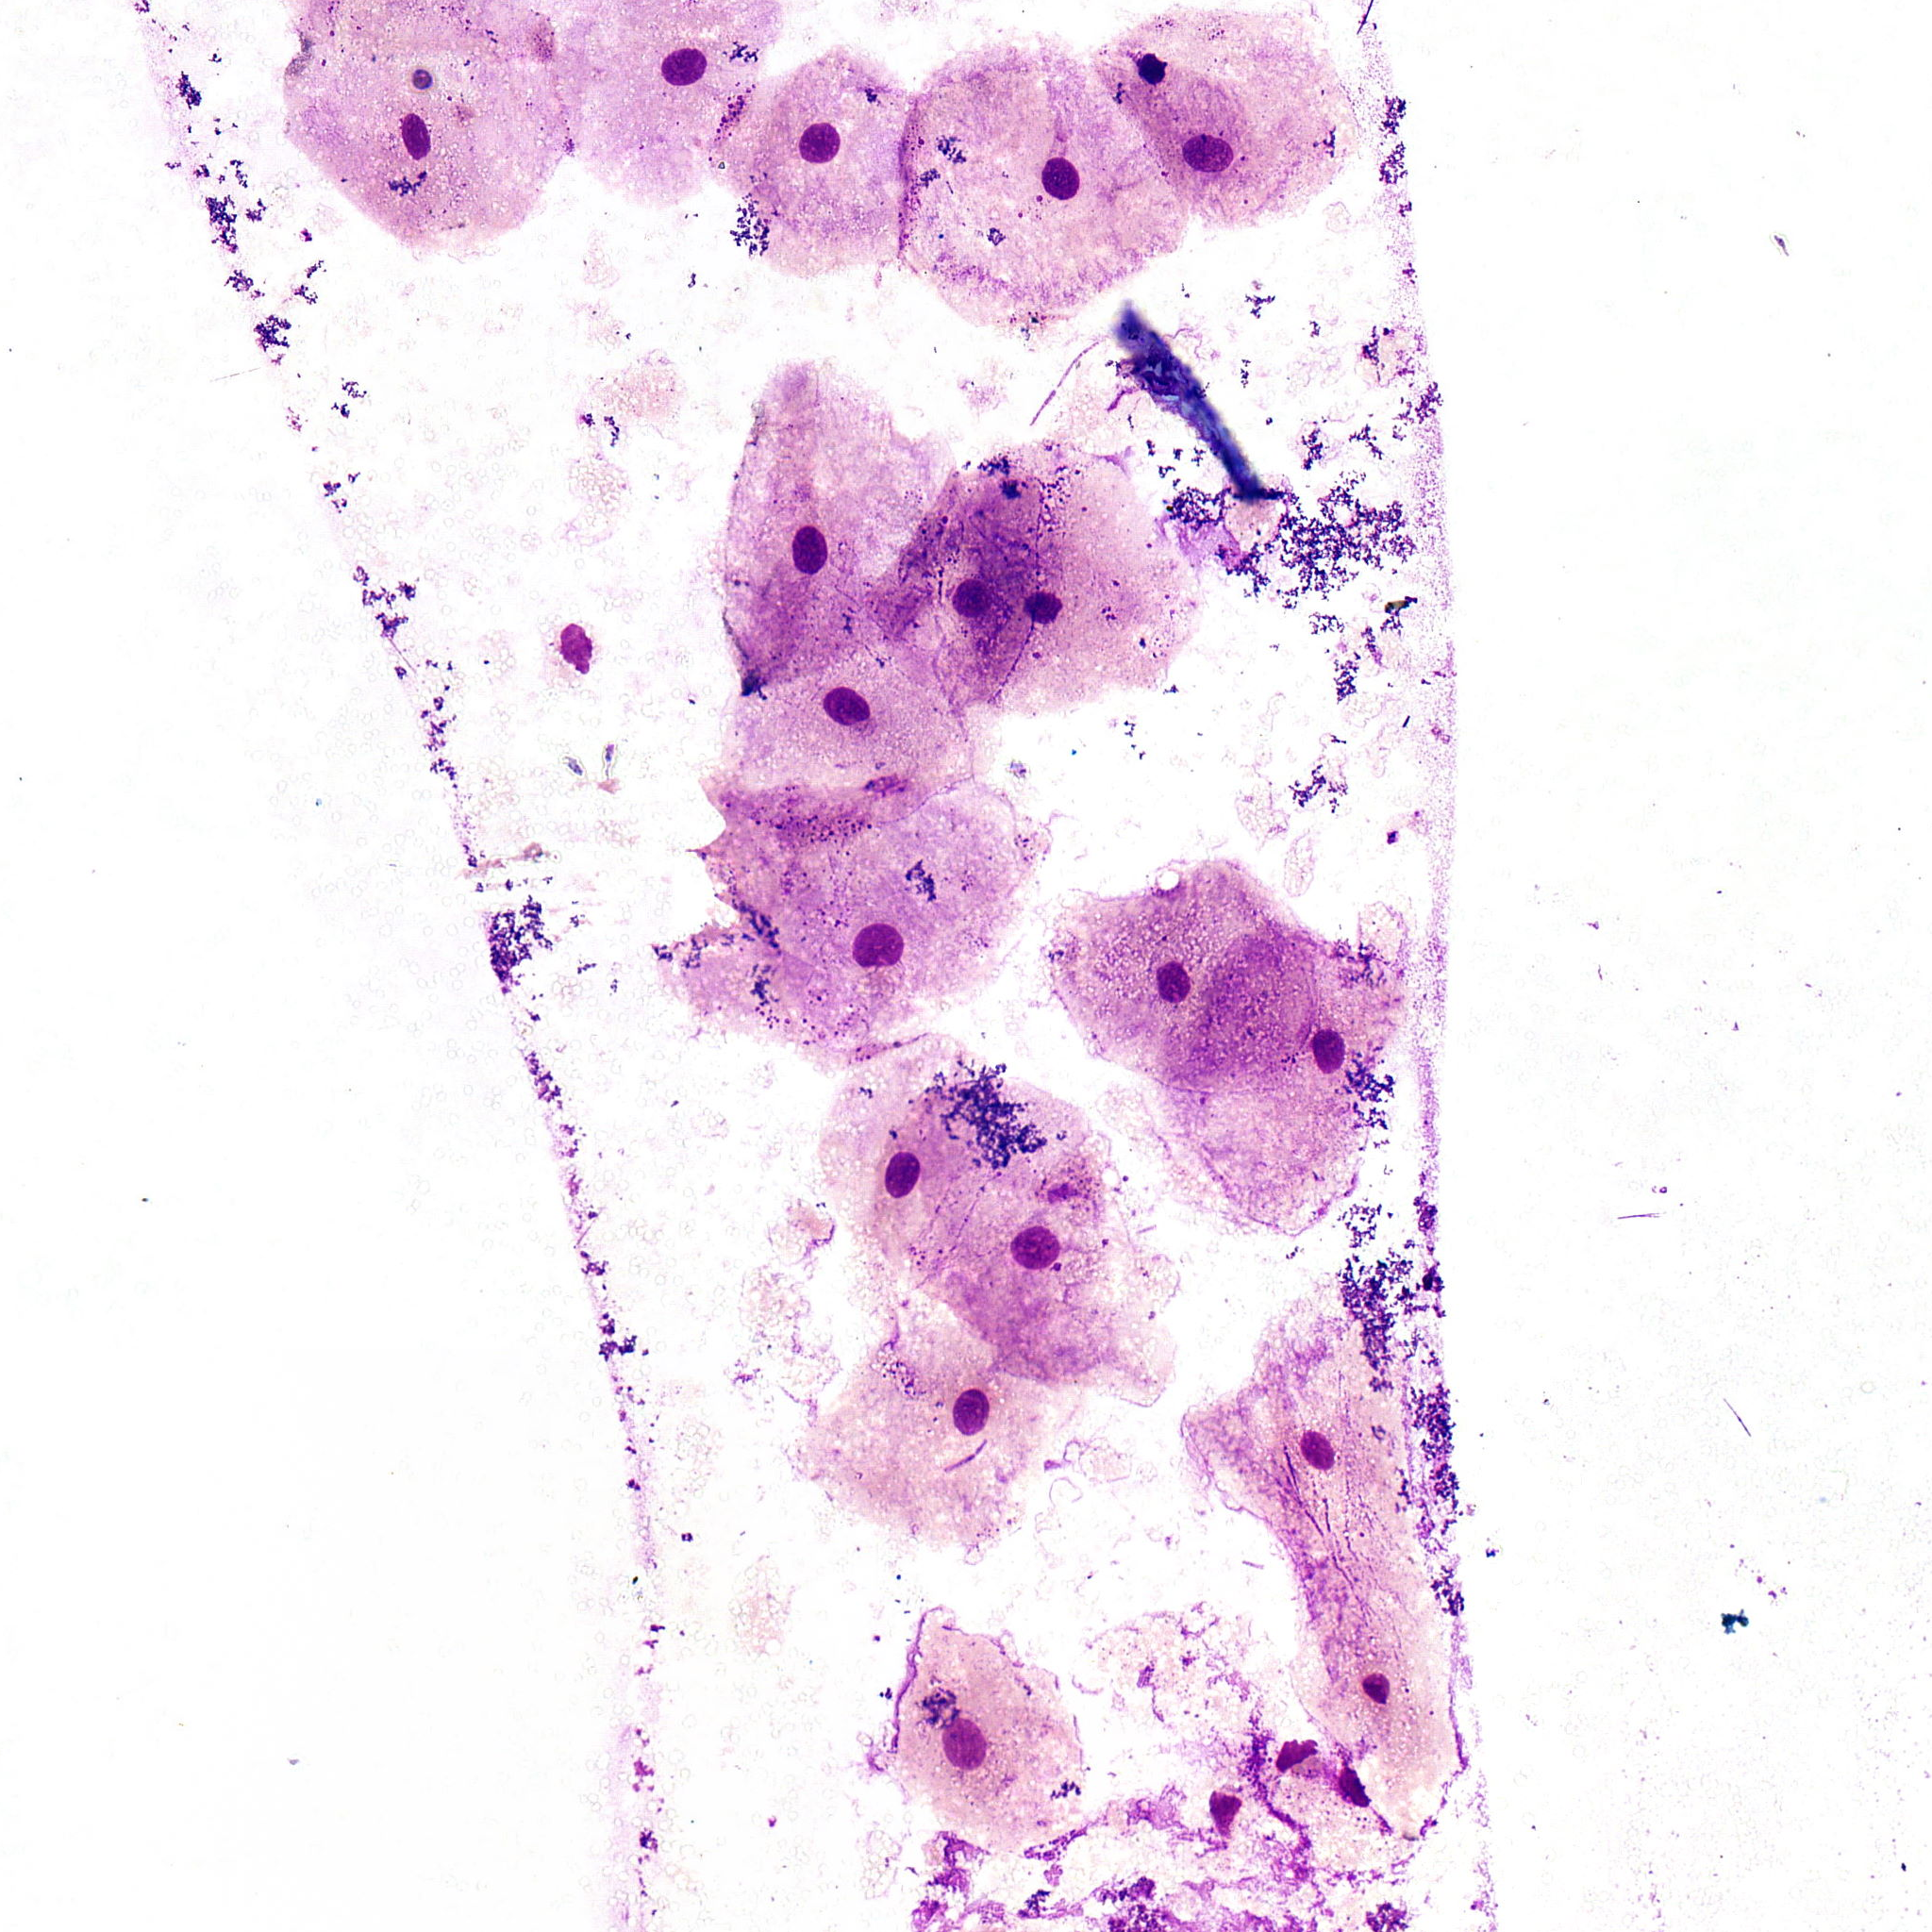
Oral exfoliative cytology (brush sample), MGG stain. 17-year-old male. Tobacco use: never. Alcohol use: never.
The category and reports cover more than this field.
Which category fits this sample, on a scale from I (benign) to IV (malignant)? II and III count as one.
Category I: benign squamous cells without atypia.
First report, for the patient: Normal.
Second report, for this slide: NILM.
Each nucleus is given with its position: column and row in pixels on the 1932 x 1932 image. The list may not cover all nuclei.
Nuclei: column 684, row 67; column 416, row 135; column 819, row 142; column 1208, row 154; column 1061, row 178; column 811, row 551; column 972, row 599; column 1043, row 608; column 847, row 707; column 878, row 946; column 1173, row 983; column 1328, row 1051; column 902, row 1174; column 1035, row 1248; column 972, row 1413; column 1317, row 1450; column 1375, row 1690; column 965, row 1744